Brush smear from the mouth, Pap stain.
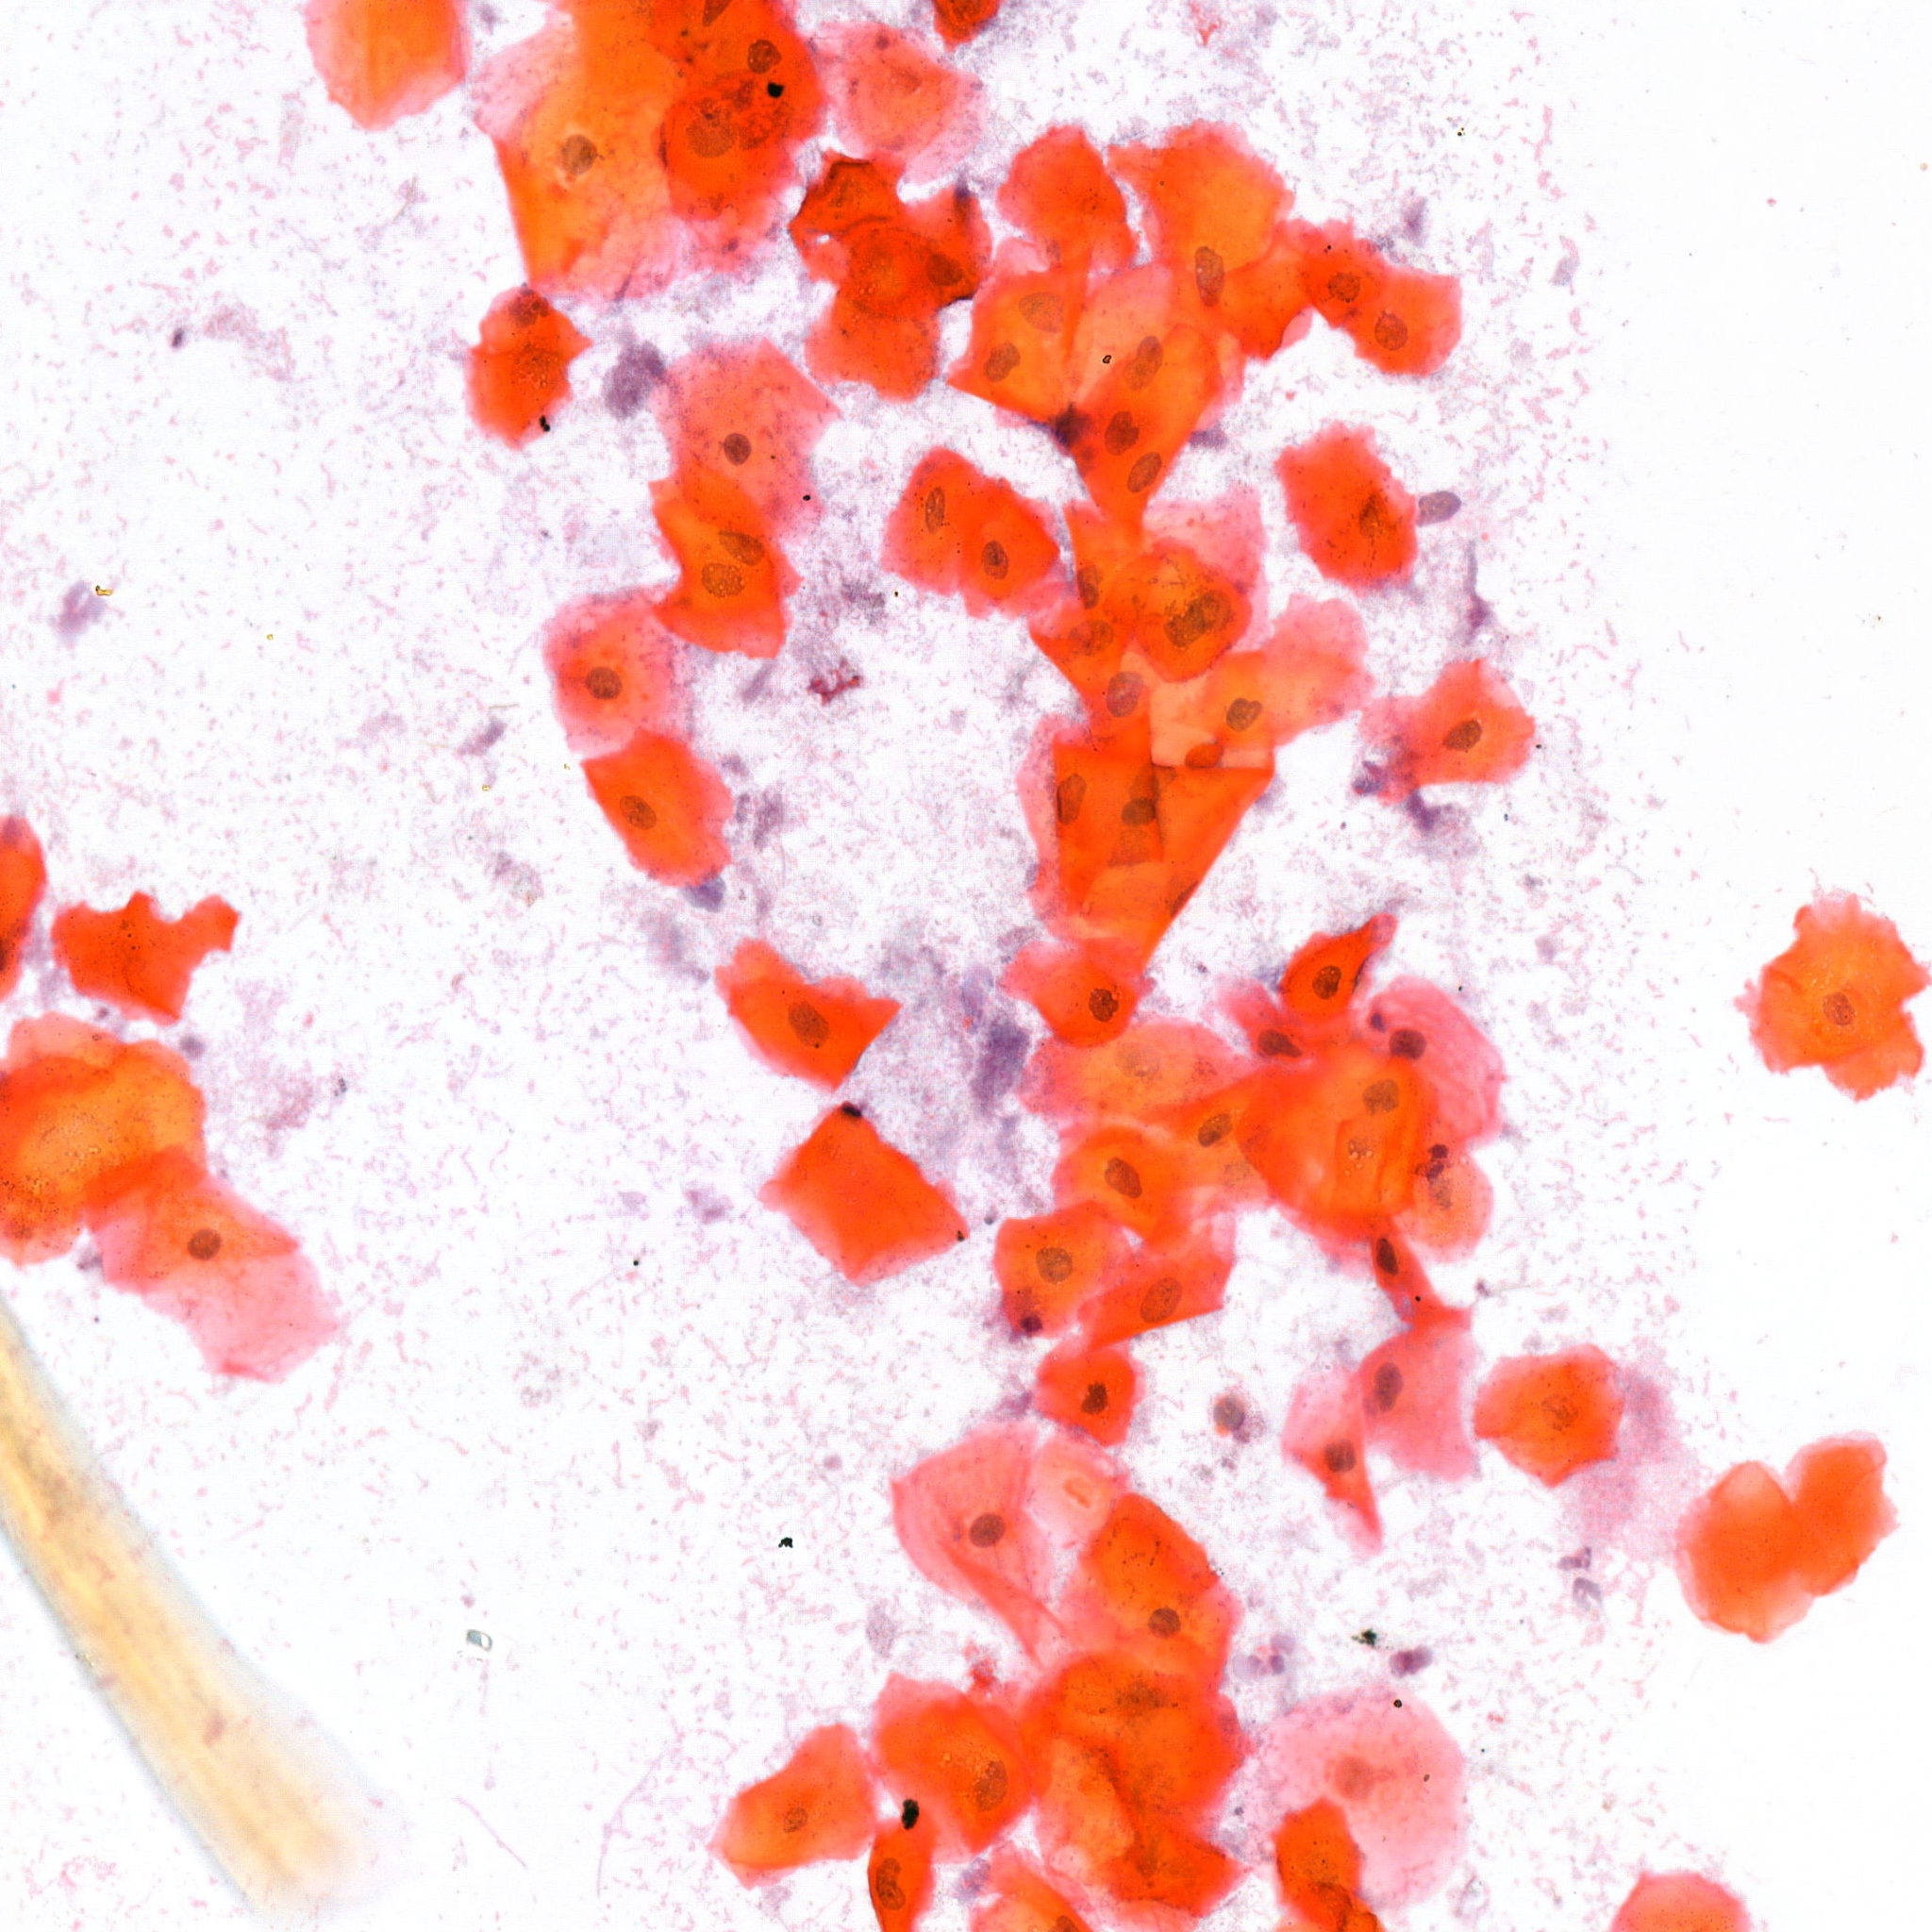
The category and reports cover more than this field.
Cytological category of the sample: I of IV, normal or benign squamous epithelial cells, no cytological atypia.
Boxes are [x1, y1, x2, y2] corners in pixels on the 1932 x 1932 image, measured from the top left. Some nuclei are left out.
Nuclei: [701, 0, 729, 25]; [749, 40, 780, 72]; [688, 119, 734, 156]; [561, 135, 595, 175]; [924, 254, 963, 287]; [1194, 247, 1224, 305]; [1327, 272, 1361, 304]; [1019, 292, 1064, 332]; [1373, 314, 1409, 351]; [982, 340, 1020, 384]; [1124, 337, 1165, 387]; [1105, 408, 1140, 455]; [724, 432, 752, 466]; [1124, 450, 1161, 494]; [924, 487, 946, 534]; [1359, 500, 1391, 536]; [720, 530, 761, 564]; [980, 540, 1008, 584]; [700, 564, 743, 596]; [1077, 566, 1101, 608]; [1205, 589, 1234, 630]; [1167, 606, 1206, 647]; [1066, 621, 1115, 655]; [586, 668, 623, 702]; [1106, 670, 1144, 718]; [1225, 700, 1260, 729]; [1441, 719, 1482, 753]; [1185, 744, 1224, 770]; [1054, 774, 1085, 823]; [619, 793, 658, 829]; [1121, 798, 1156, 826]; [1312, 965, 1342, 1001]; [1089, 989, 1119, 1024]; [1821, 991, 1855, 1027]; [789, 1000, 827, 1050]; [1390, 1028, 1424, 1058]; [1259, 1031, 1300, 1057]; [1361, 1079, 1399, 1115]; [1196, 1113, 1234, 1145]; [1105, 1157, 1142, 1198]; [189, 1230, 222, 1260]; [1376, 1241, 1396, 1273]; [1035, 1245, 1072, 1285]; [1141, 1278, 1183, 1324]; [1371, 1363, 1402, 1414]; [1081, 1380, 1109, 1417]; [1541, 1395, 1578, 1431]; [1322, 1438, 1358, 1474]; [970, 1513, 1008, 1548]; [1147, 1606, 1180, 1639]; [1334, 1757, 1372, 1799]; [975, 1759, 1007, 1810]; [780, 1807, 808, 1832]; [1130, 1844, 1159, 1877]; [874, 1857, 908, 1909]; [1307, 1878, 1351, 1931]; [1057, 1916, 1078, 1932]
Original report on the patient: Focal dense lymphocytic infiltrate with fibrosis.
Later read of this slide: Normal, cluster.